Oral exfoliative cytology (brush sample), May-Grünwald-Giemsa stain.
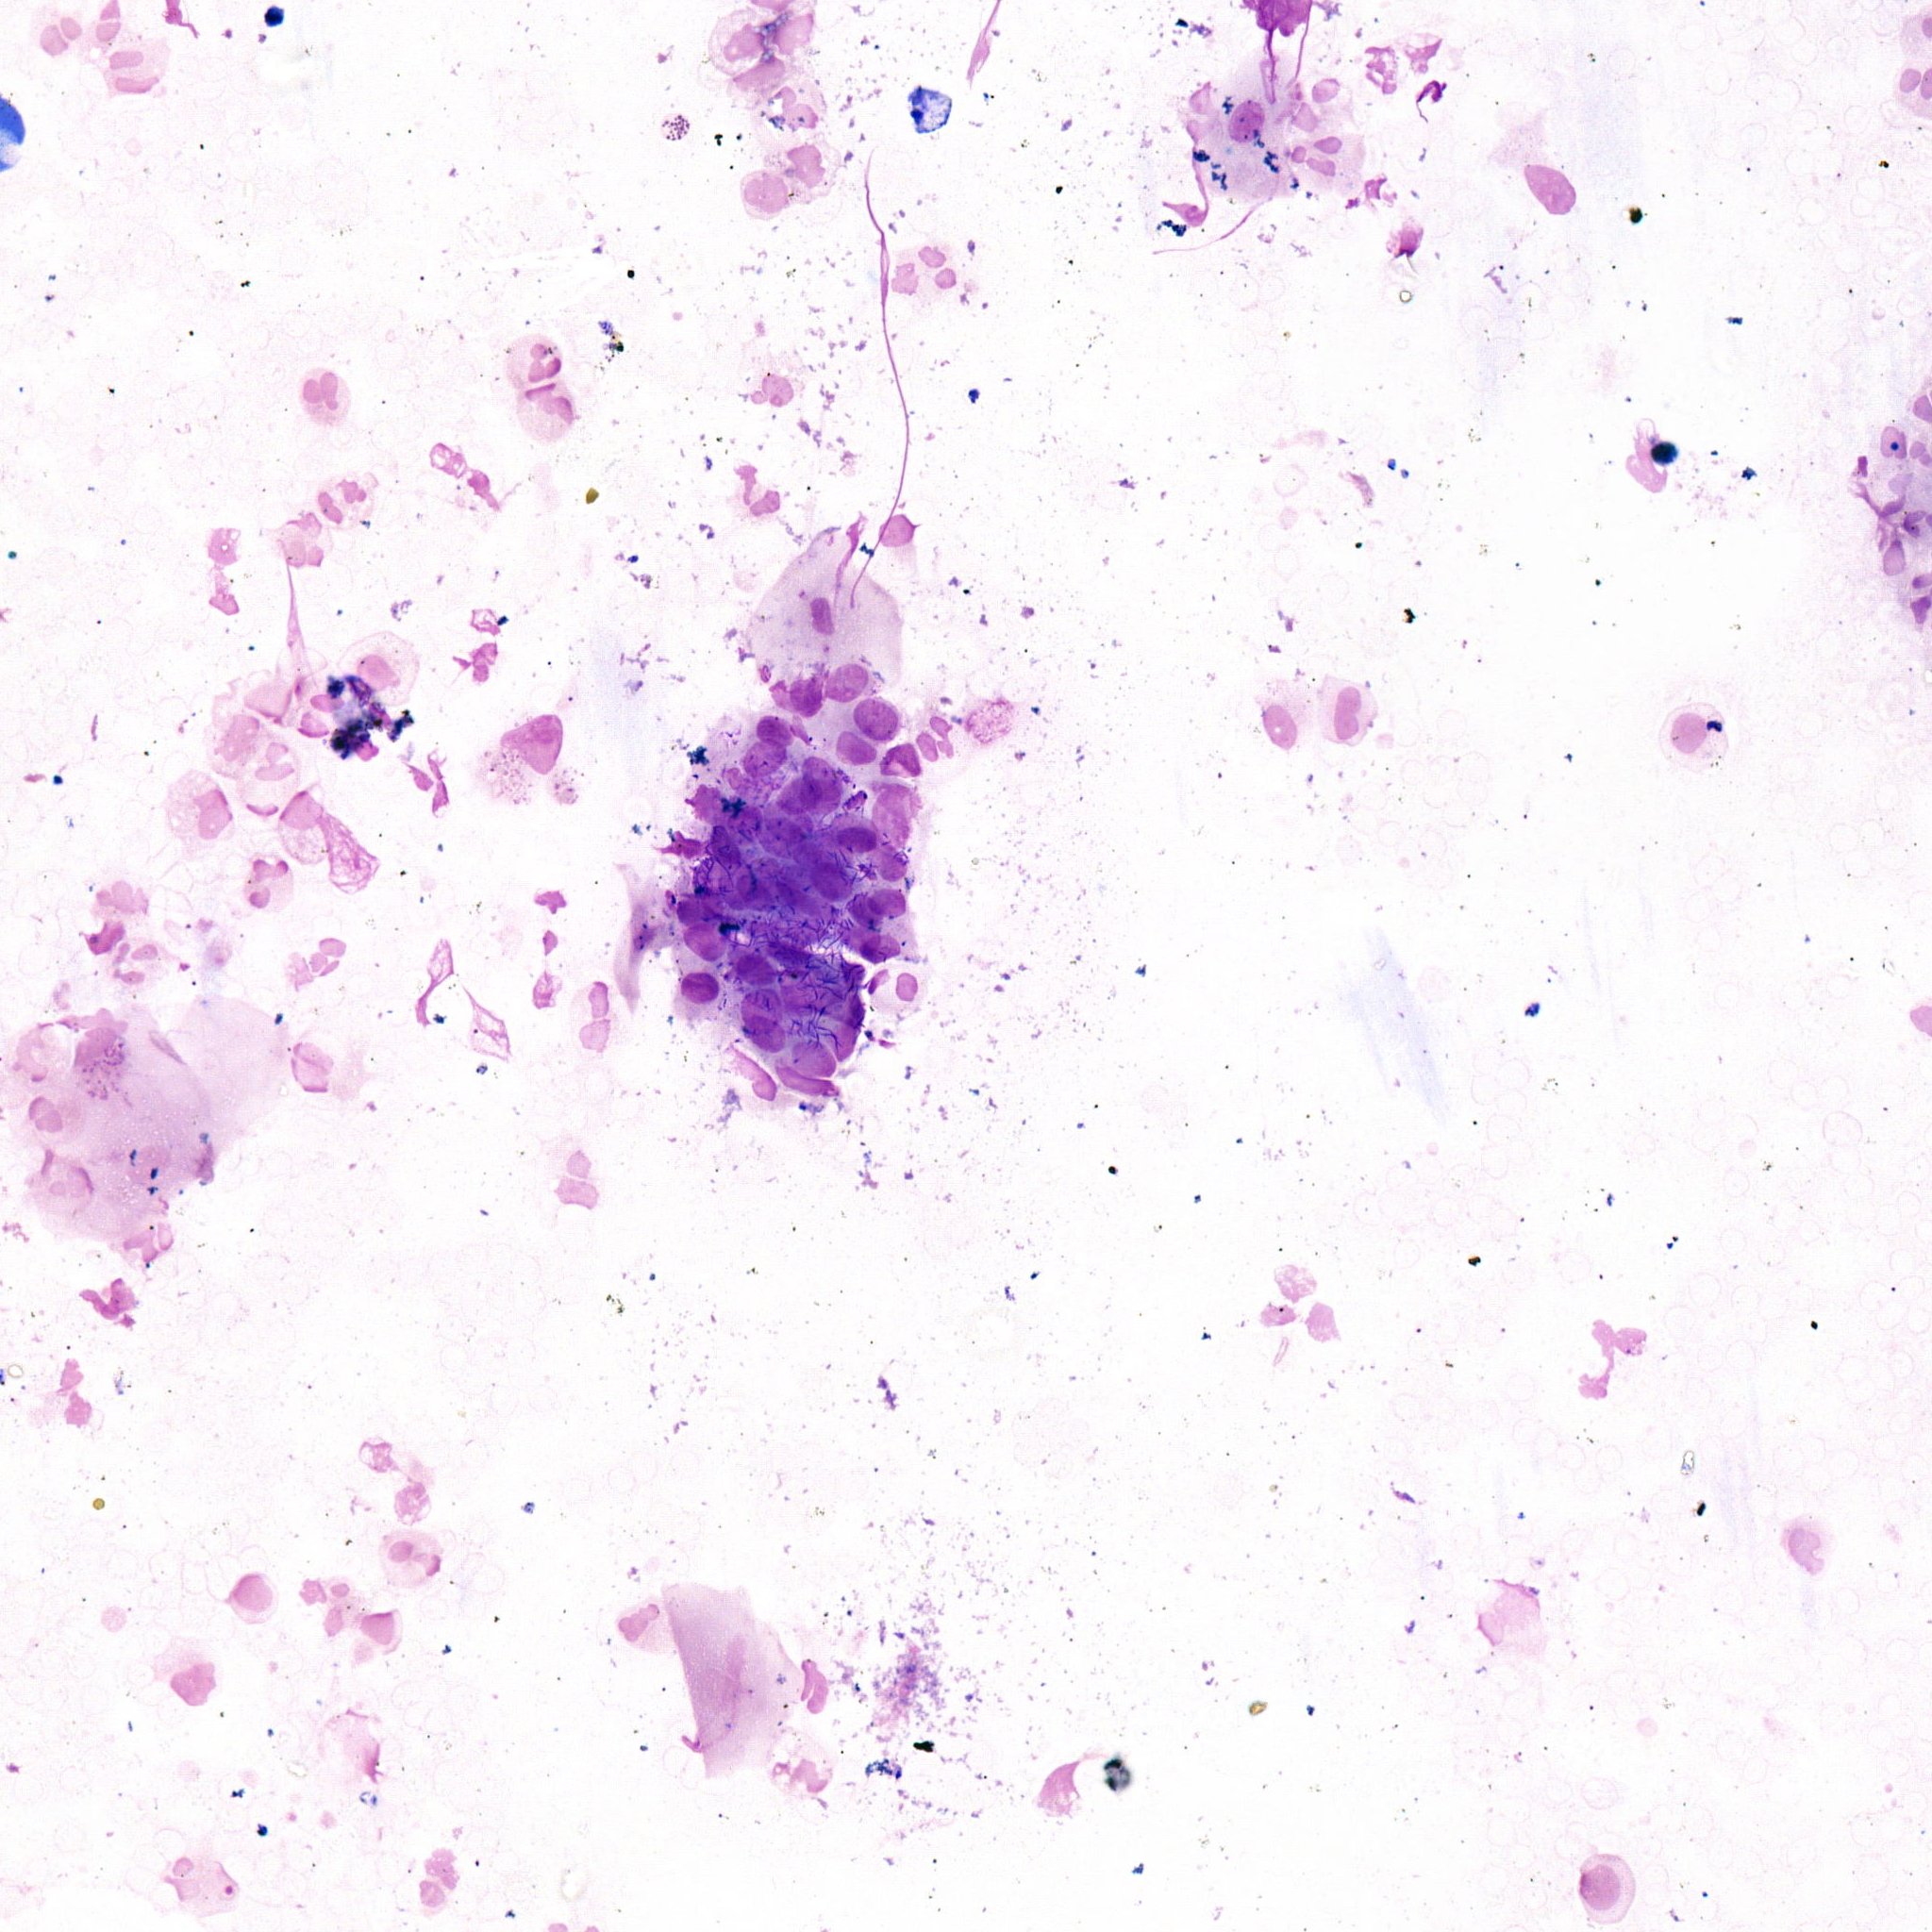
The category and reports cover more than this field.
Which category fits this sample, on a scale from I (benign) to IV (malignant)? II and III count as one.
Category II or III: mild changes up to atypical or suspicious cells, not definitely malignant.
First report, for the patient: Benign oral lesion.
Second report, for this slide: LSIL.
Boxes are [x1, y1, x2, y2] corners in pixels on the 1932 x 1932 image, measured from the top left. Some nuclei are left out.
Nuclei: [809, 597, 833, 635]; [824, 662, 868, 701]; [786, 675, 823, 716]; [853, 697, 898, 741]; [756, 715, 792, 748]; [836, 731, 875, 764]; [758, 817, 804, 856]; [836, 824, 876, 852]; [809, 860, 851, 900]; [737, 877, 771, 909]; [841, 924, 872, 950]; [682, 921, 726, 959]; [735, 954, 774, 984]; [678, 972, 719, 1004]